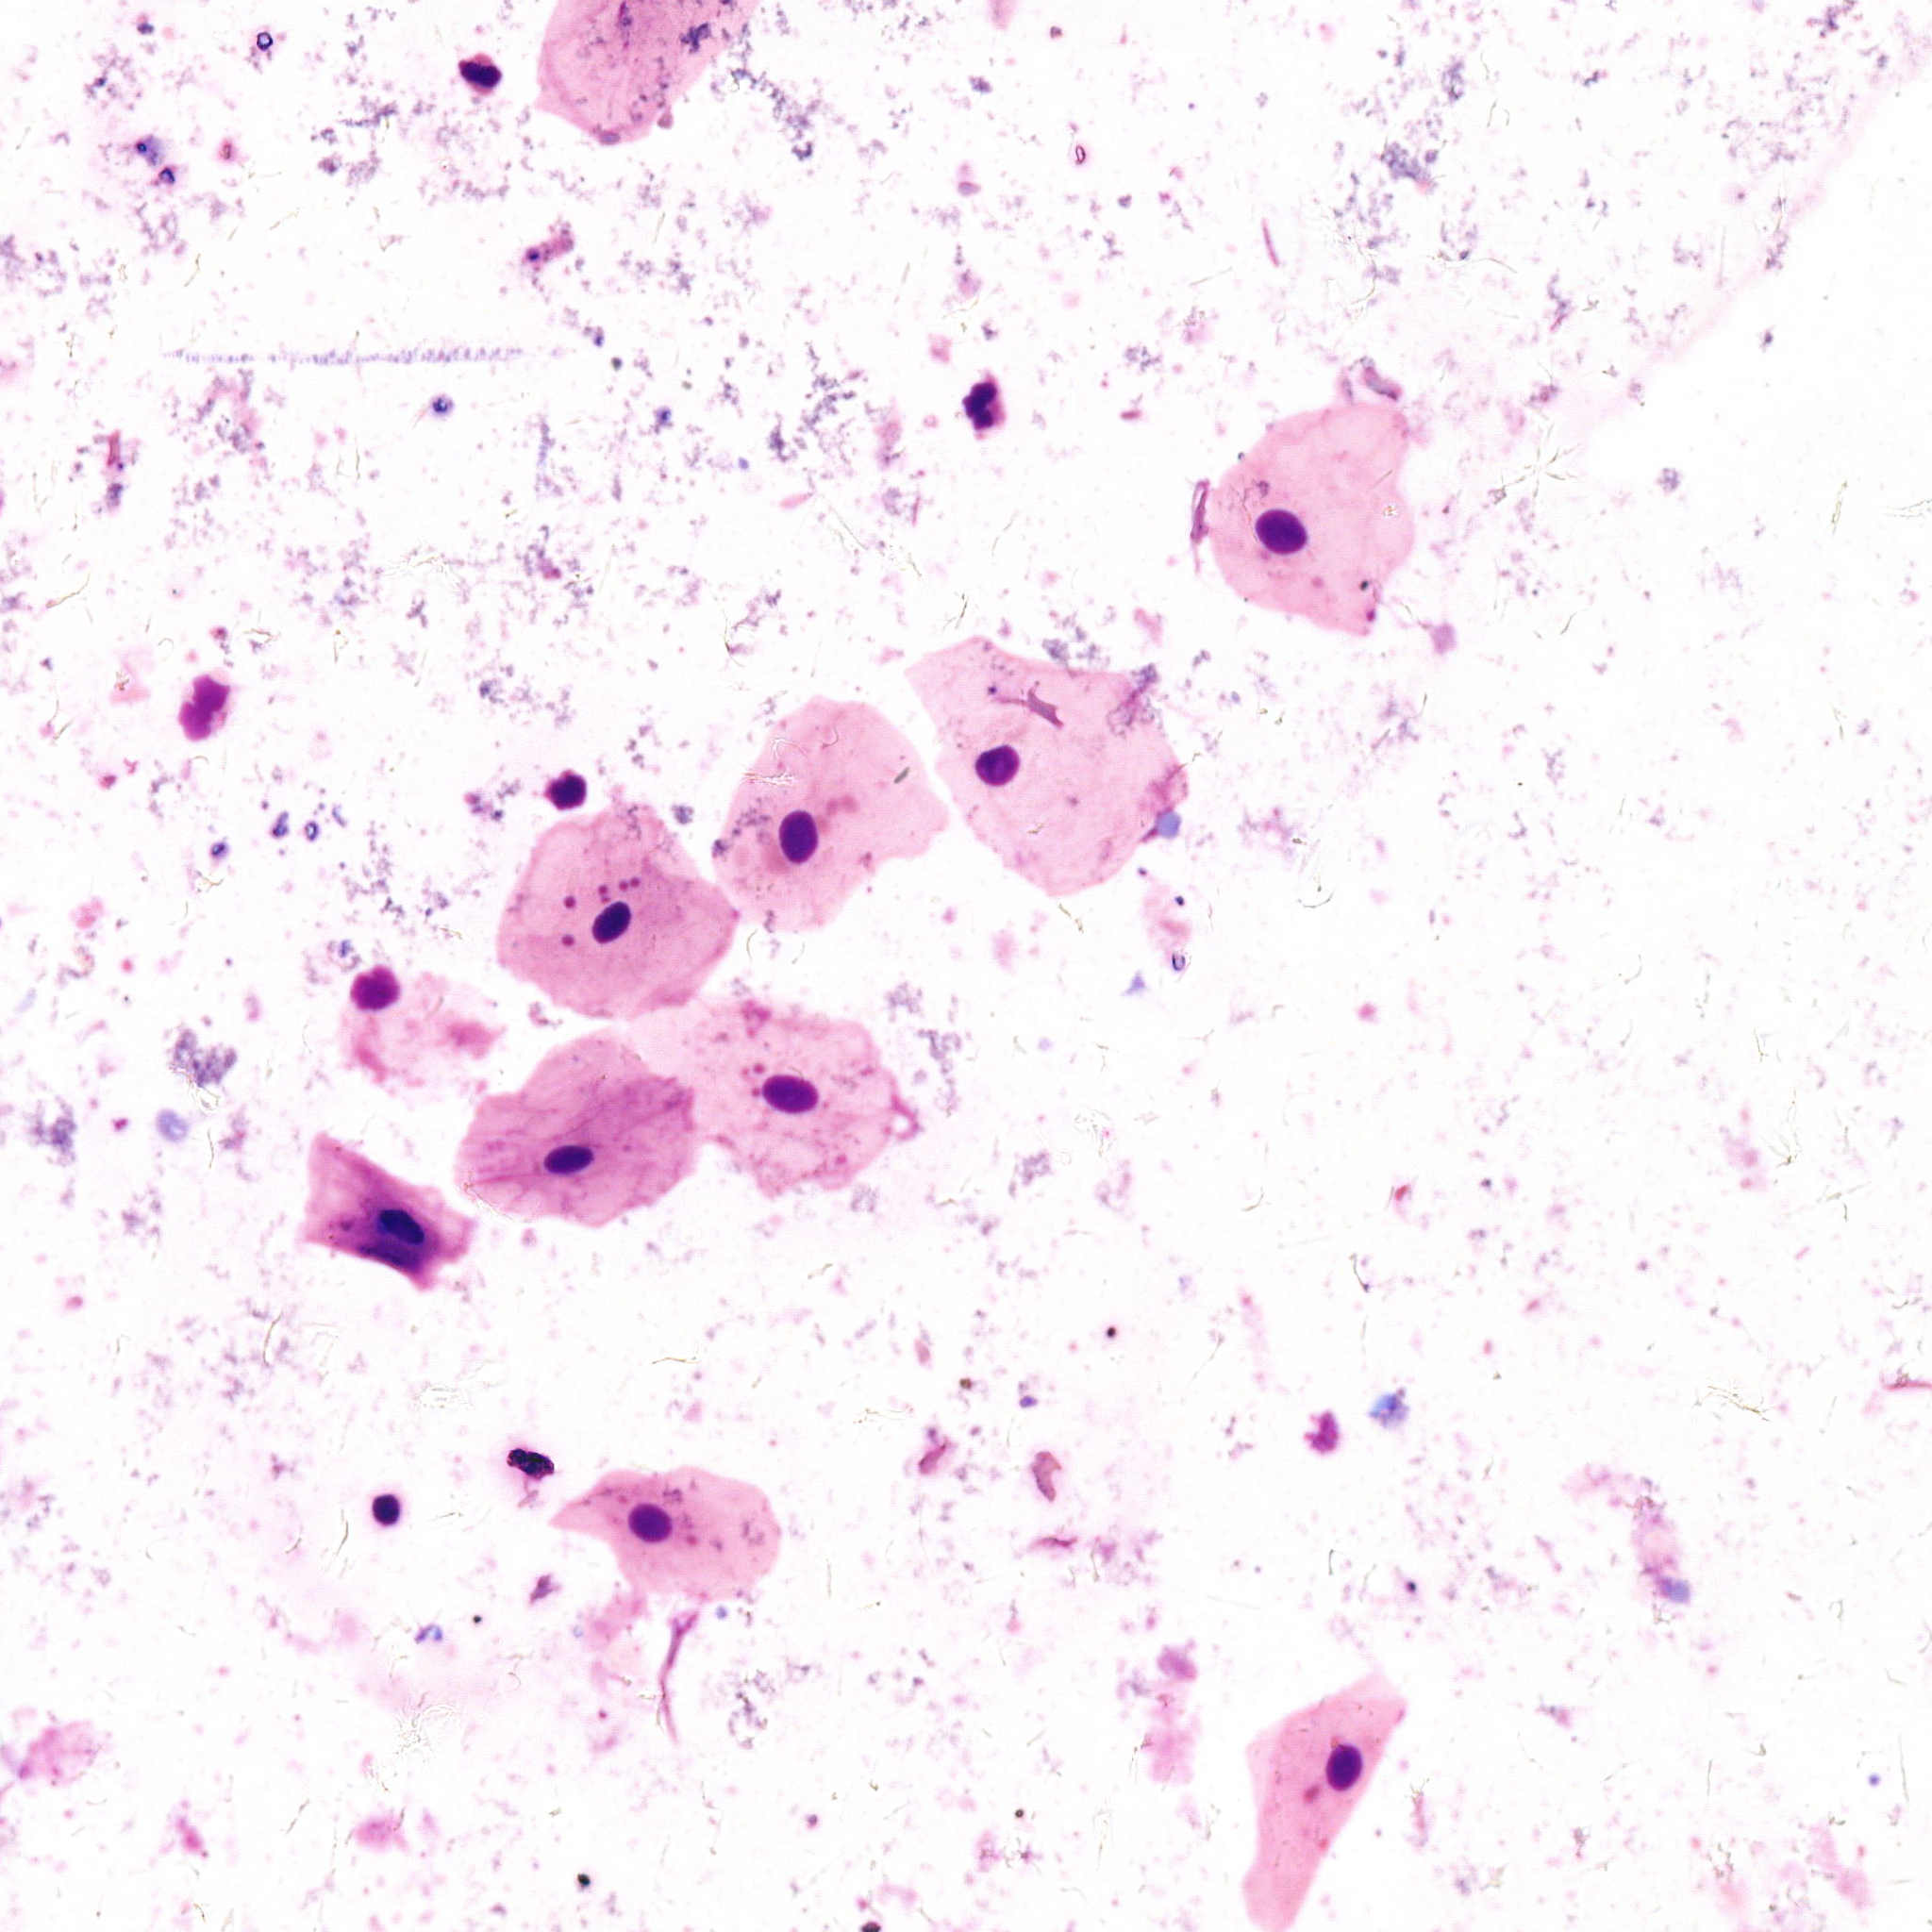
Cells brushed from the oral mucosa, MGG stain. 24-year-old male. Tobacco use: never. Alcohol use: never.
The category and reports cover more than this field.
The sample was graded category I on a scale from I to IV: benign squamous cells without atypia.
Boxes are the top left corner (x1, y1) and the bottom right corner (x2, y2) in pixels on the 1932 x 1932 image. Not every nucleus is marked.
Nuclei: x1=1255, y1=508, x2=1309, y2=552; x1=976, y1=744, x2=1021, y2=785; x1=780, y1=811, x2=822, y2=864; x1=591, y1=901, x2=630, y2=944; x1=761, y1=1075, x2=819, y2=1114; x1=544, y1=1146, x2=593, y2=1176; x1=379, y1=1209, x2=424, y2=1244; x1=630, y1=1504, x2=671, y2=1544; x1=1325, y1=1744, x2=1361, y2=1791
First report, for the patient: Normal.
Second report, for this slide: Normal.